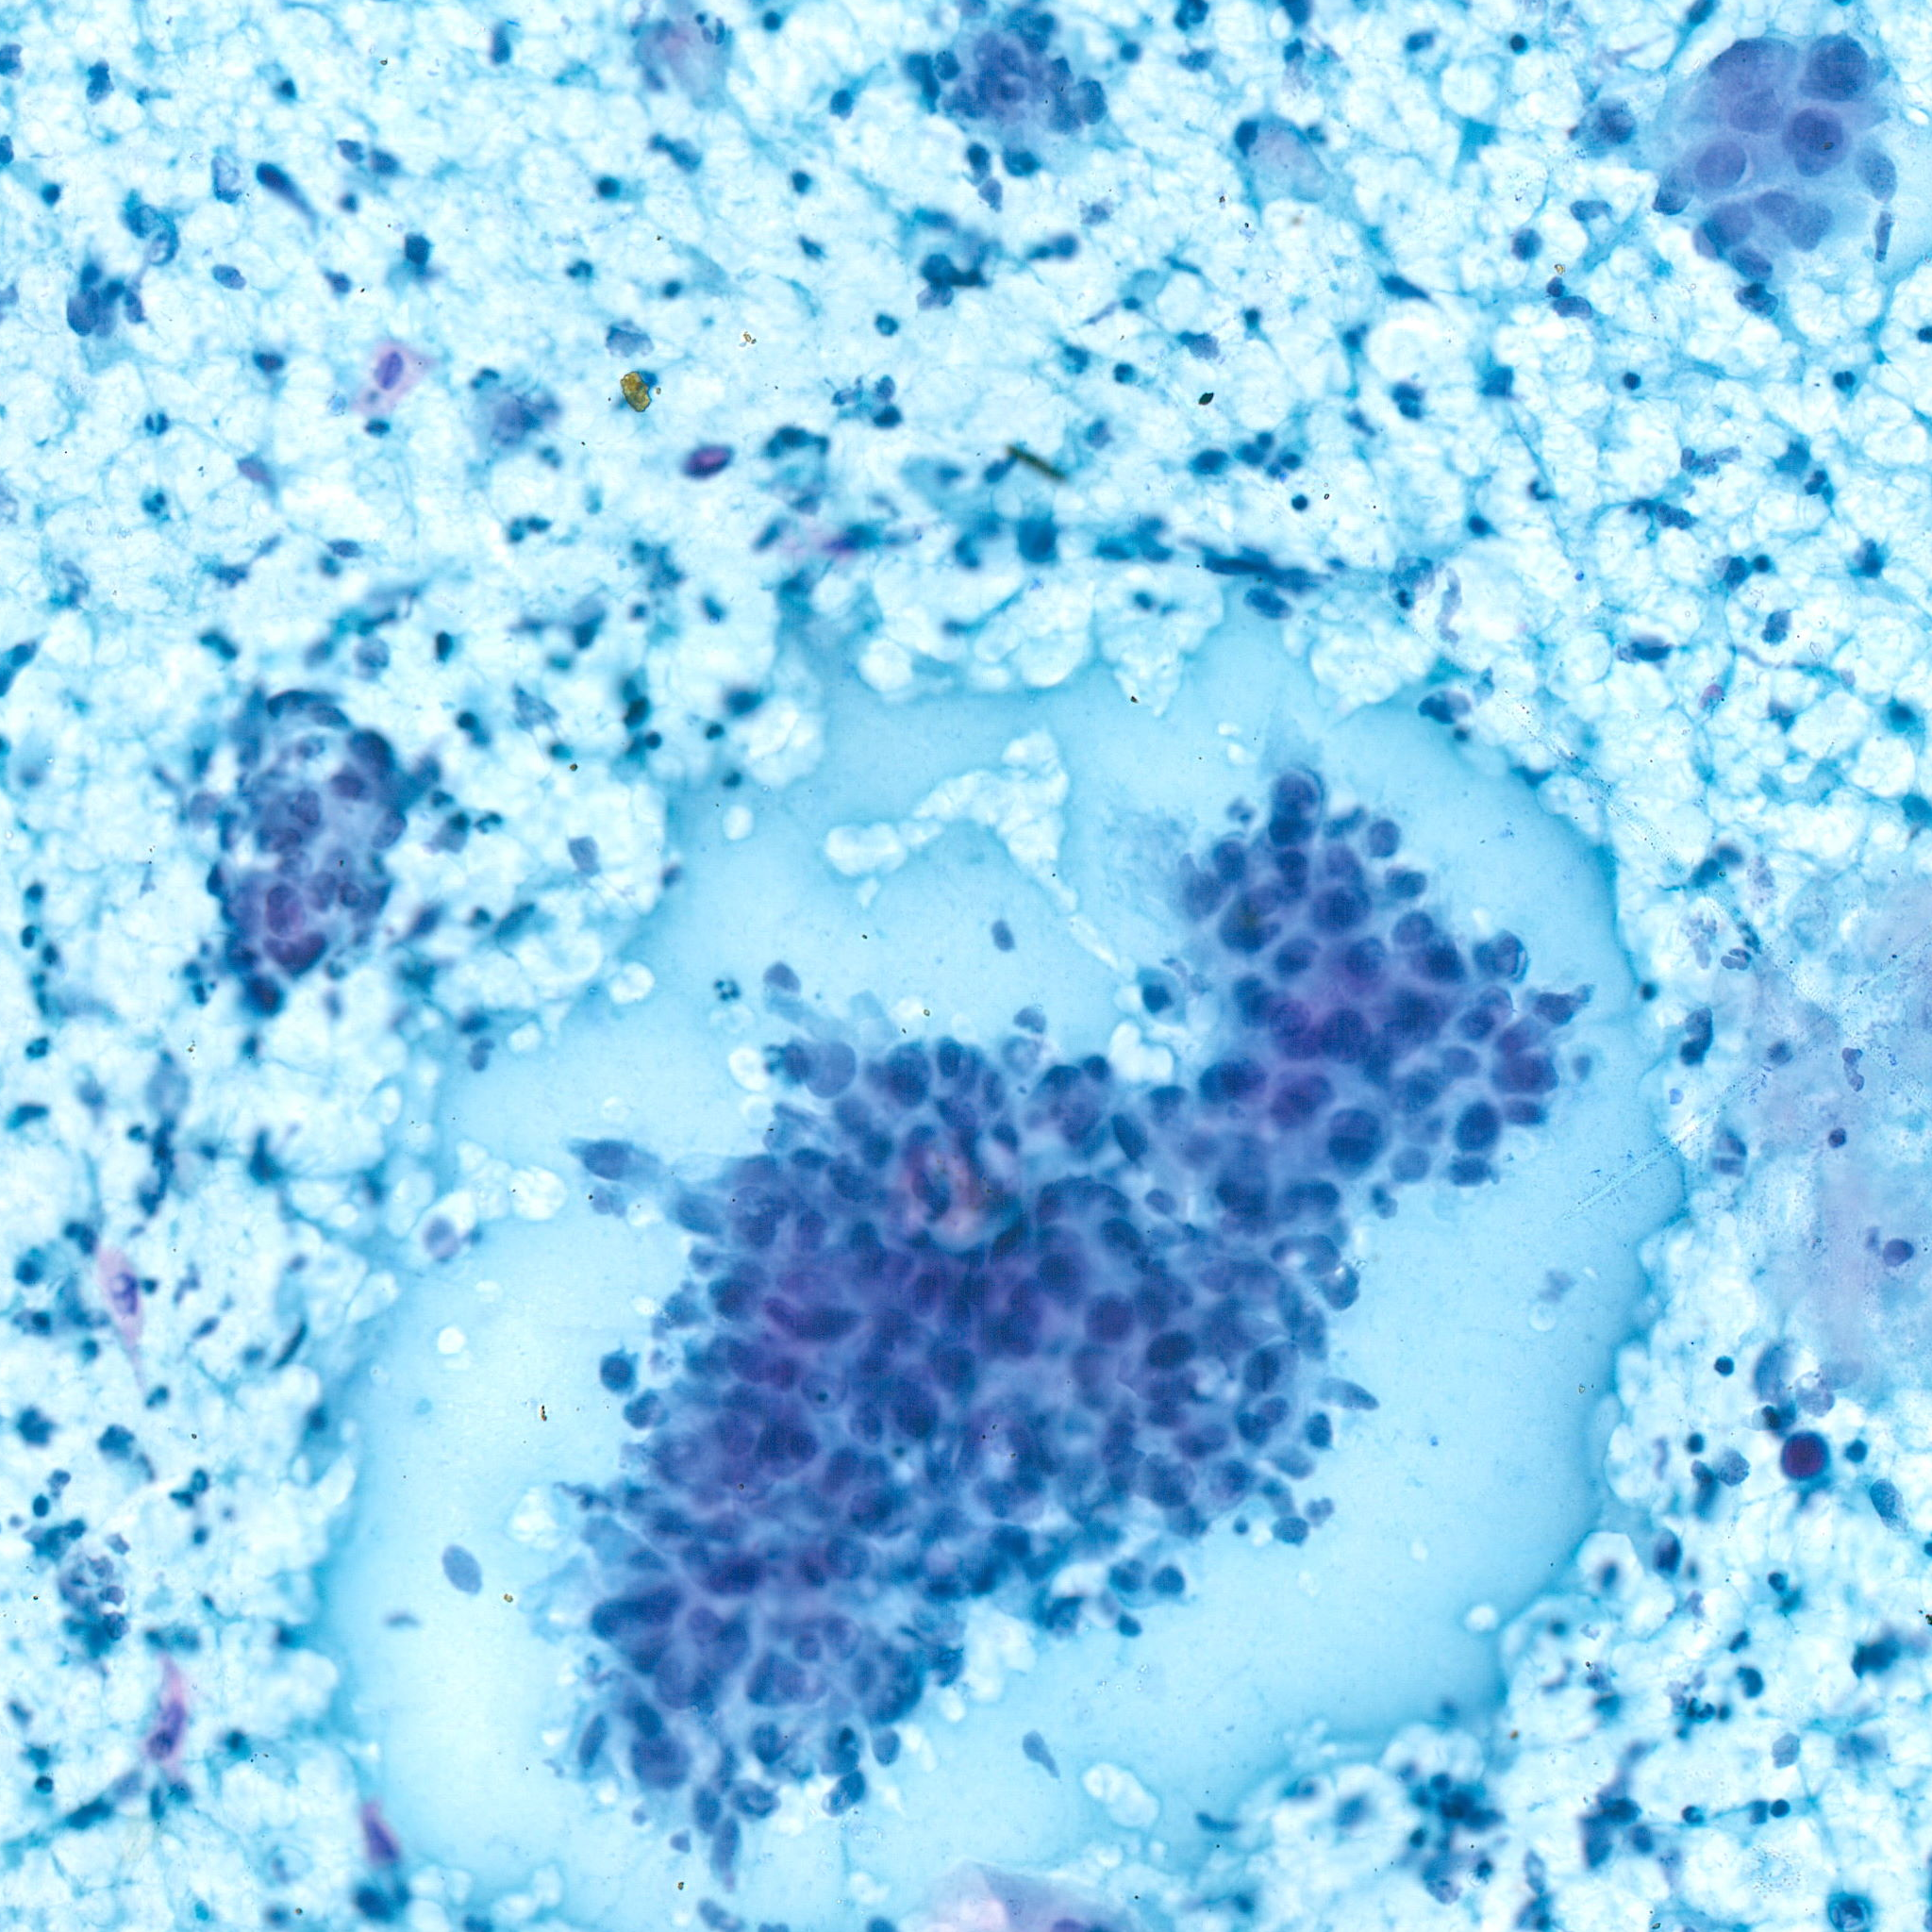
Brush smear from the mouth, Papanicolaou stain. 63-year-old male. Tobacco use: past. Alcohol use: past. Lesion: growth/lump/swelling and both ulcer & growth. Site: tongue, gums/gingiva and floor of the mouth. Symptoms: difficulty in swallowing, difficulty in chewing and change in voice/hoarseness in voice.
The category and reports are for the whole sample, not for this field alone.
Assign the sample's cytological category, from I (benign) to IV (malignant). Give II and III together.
Category IV: malignant cells with marked atypia.
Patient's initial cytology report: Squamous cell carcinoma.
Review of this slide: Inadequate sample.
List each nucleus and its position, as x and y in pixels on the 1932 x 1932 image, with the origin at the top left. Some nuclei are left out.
Nuclei: x=1753, y=63; x=946, y=66; x=1835, y=68; x=1089, y=101; x=1757, y=110; x=1819, y=143; x=1722, y=164; x=1779, y=210; x=1814, y=227; x=1724, y=230; x=1753, y=265; x=373, y=756; x=351, y=781; x=1292, y=810; x=1383, y=838; x=1231, y=862; x=1293, y=869; x=1347, y=870; x=1406, y=883; x=321, y=890; x=1205, y=896; x=1342, y=910; x=288, y=912; x=1252, y=917; x=1412, y=927; x=295, y=951; x=1496, y=953; x=1297, y=956; x=1441, y=957; x=1366, y=961; x=1257, y=1001; x=1485, y=1013; x=1288, y=1022; x=1415, y=1024; x=1522, y=1035; x=1345, y=1037; x=832, y=1070; x=1527, y=1077; x=909, y=1077; x=1230, y=1083; x=1301, y=1100; x=1478, y=1129; x=1131, y=1134; x=1356, y=1144; x=1383, y=1201; x=1061, y=1282; x=926, y=1291; x=1109, y=1315; x=1020, y=1318; x=811, y=1321; x=1172, y=1349; x=764, y=1366; x=951, y=1366; x=914, y=1407; x=1318, y=1430; x=803, y=1447; x=1292, y=1461; x=838, y=1474; x=1166, y=1482; x=733, y=1575; x=633, y=1613; x=717, y=1646; x=808, y=1647; x=776, y=1681